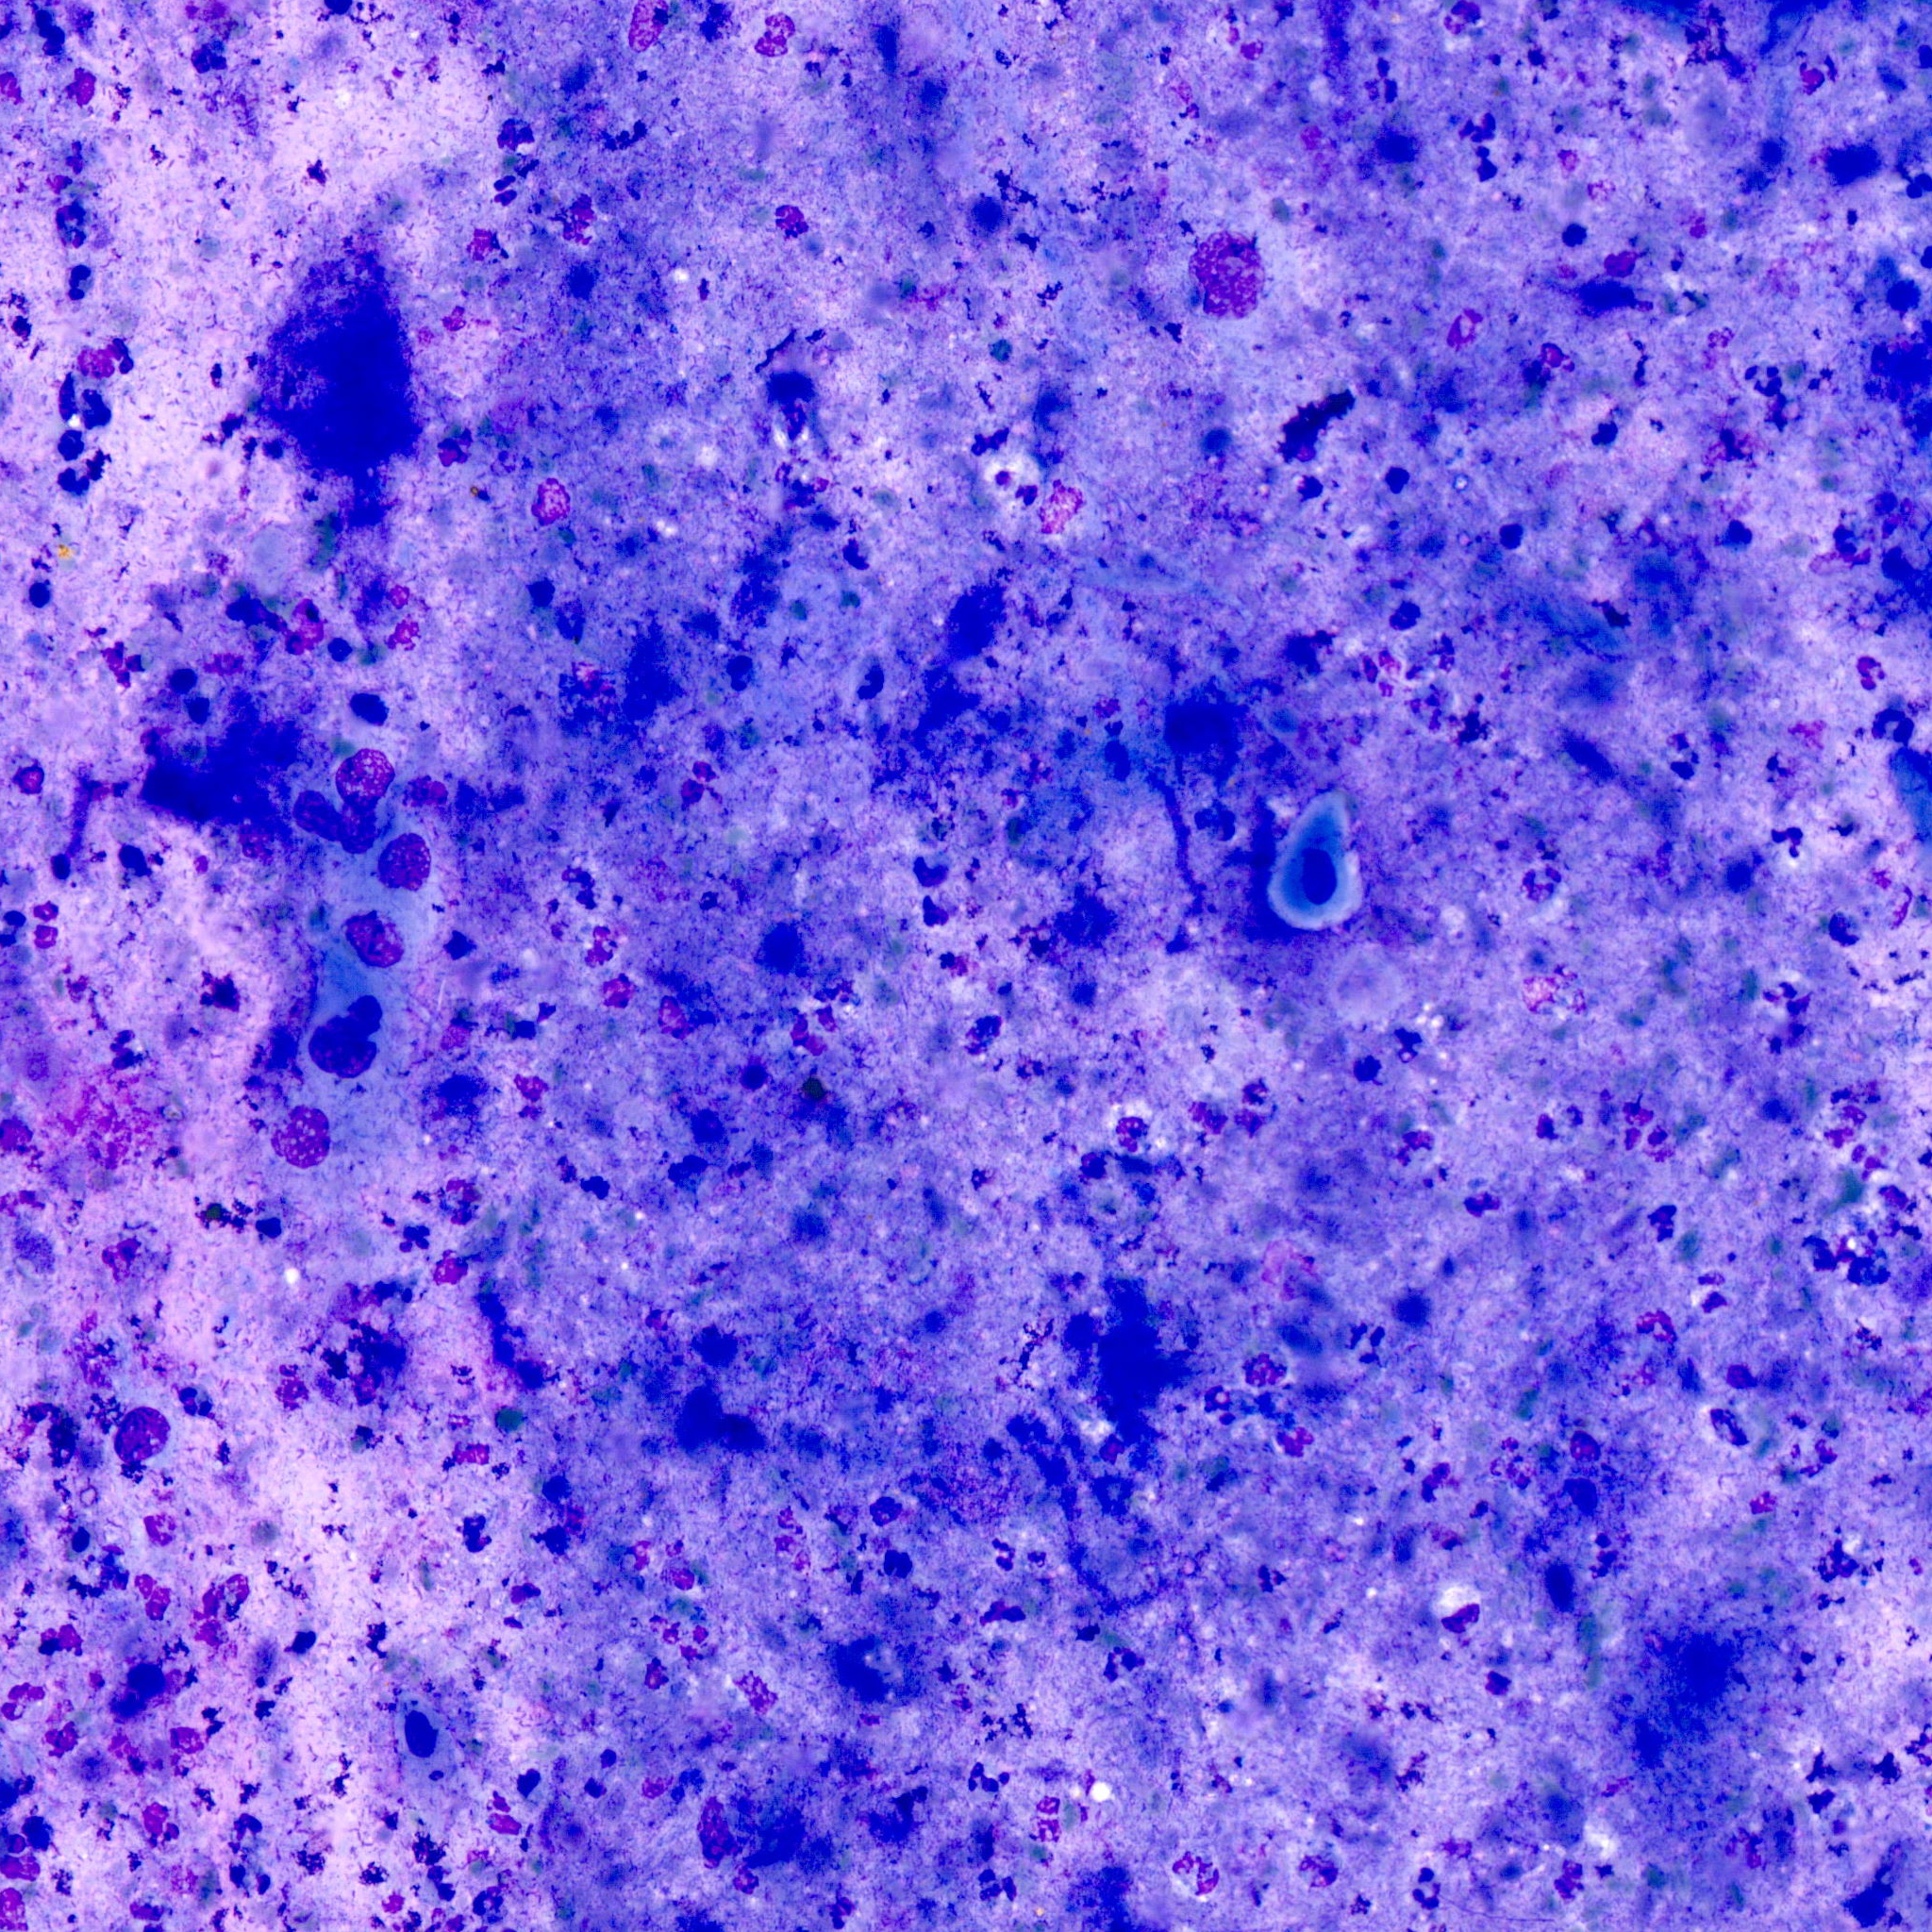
Brush smear from the mouth, May-Grünwald-Giemsa stain.
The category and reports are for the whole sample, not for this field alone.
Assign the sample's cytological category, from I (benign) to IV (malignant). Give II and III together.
Category II or III: changes from mild to suspicious, short of a definite malignant diagnosis.
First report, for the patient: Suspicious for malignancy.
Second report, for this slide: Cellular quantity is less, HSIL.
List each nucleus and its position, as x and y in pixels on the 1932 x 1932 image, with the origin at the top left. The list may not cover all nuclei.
Nuclei: x=1228, y=275; x=550, y=502; x=365, y=779; x=403, y=862; x=1318, y=875; x=375, y=940; x=344, y=1037; x=300, y=1137; x=142, y=1434